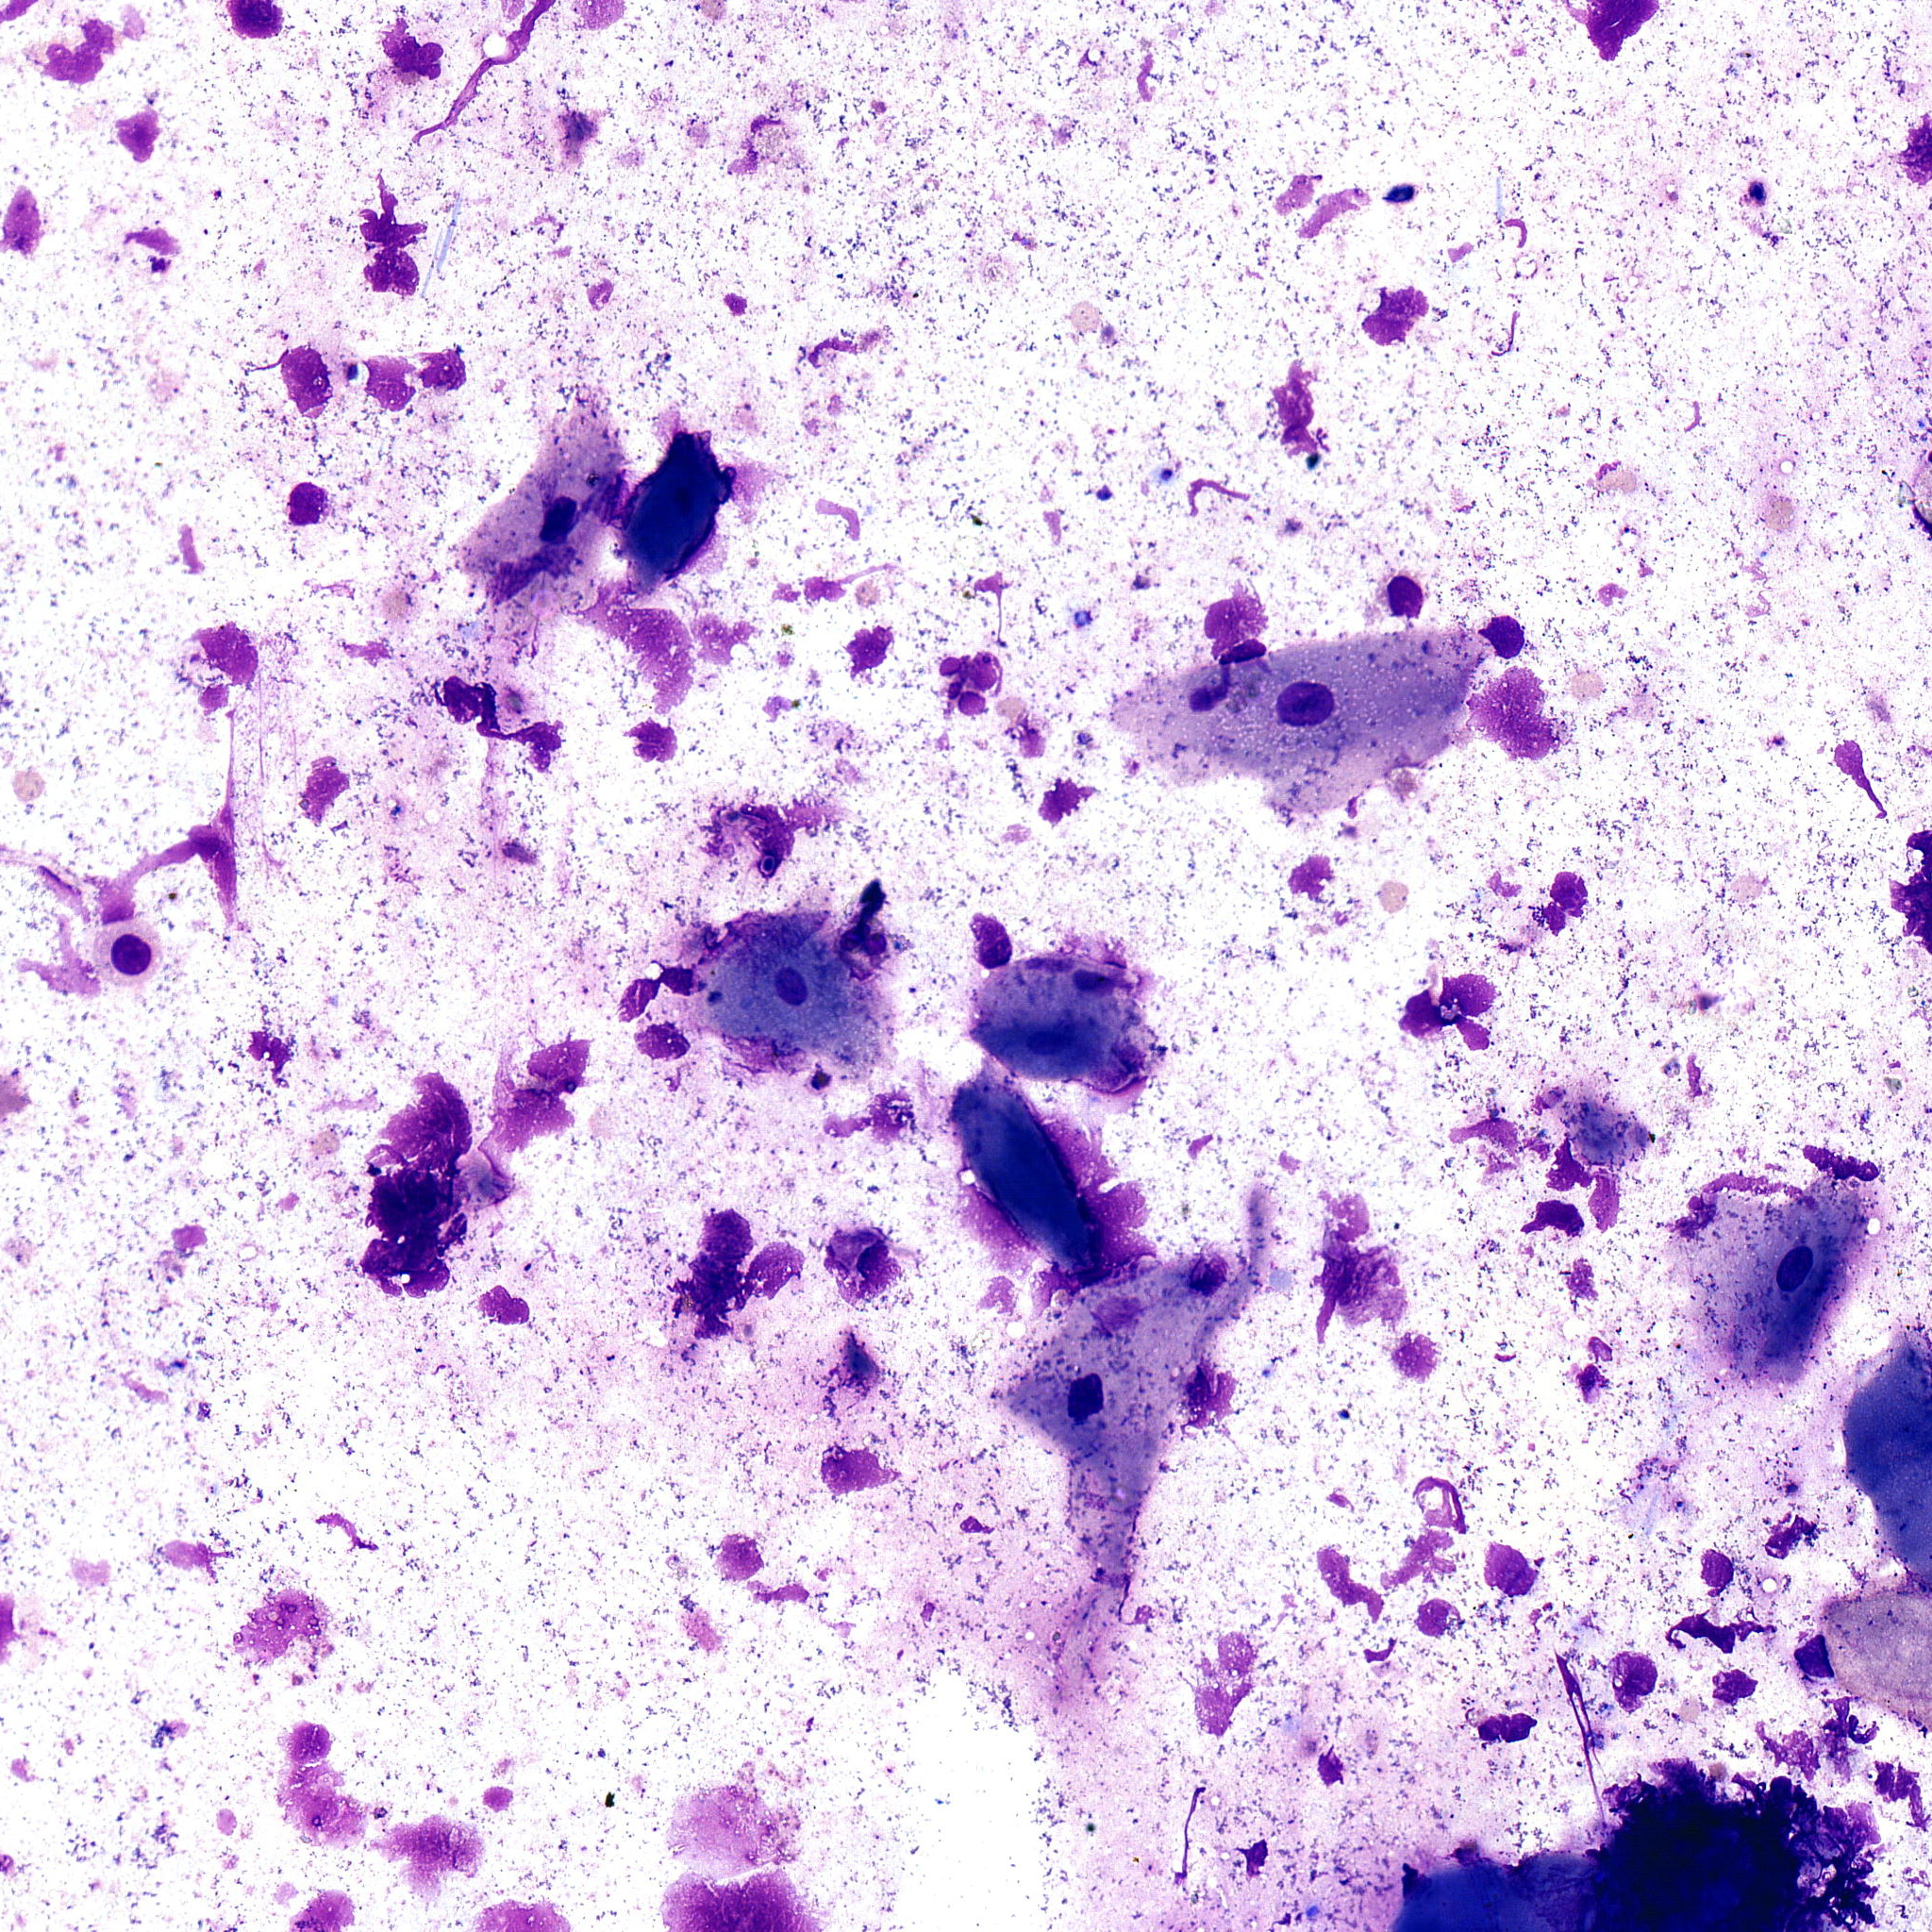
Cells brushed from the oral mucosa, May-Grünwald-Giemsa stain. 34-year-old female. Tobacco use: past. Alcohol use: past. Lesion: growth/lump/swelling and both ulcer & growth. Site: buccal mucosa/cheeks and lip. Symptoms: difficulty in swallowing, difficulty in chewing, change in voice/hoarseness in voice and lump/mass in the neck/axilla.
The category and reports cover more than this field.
Cytological category of the sample: I of IV, benign squamous cells without atypia.
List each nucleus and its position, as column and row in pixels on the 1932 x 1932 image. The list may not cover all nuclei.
Nuclei: column 683, row 500; column 558, row 520; column 1305, row 704; column 130, row 954; column 791, row 986; column 1048, row 1041; column 1794, row 1268; column 1207, row 1281; column 1086, row 1397
Original report on the patient: Normal.
Later read of this slide: Normal.